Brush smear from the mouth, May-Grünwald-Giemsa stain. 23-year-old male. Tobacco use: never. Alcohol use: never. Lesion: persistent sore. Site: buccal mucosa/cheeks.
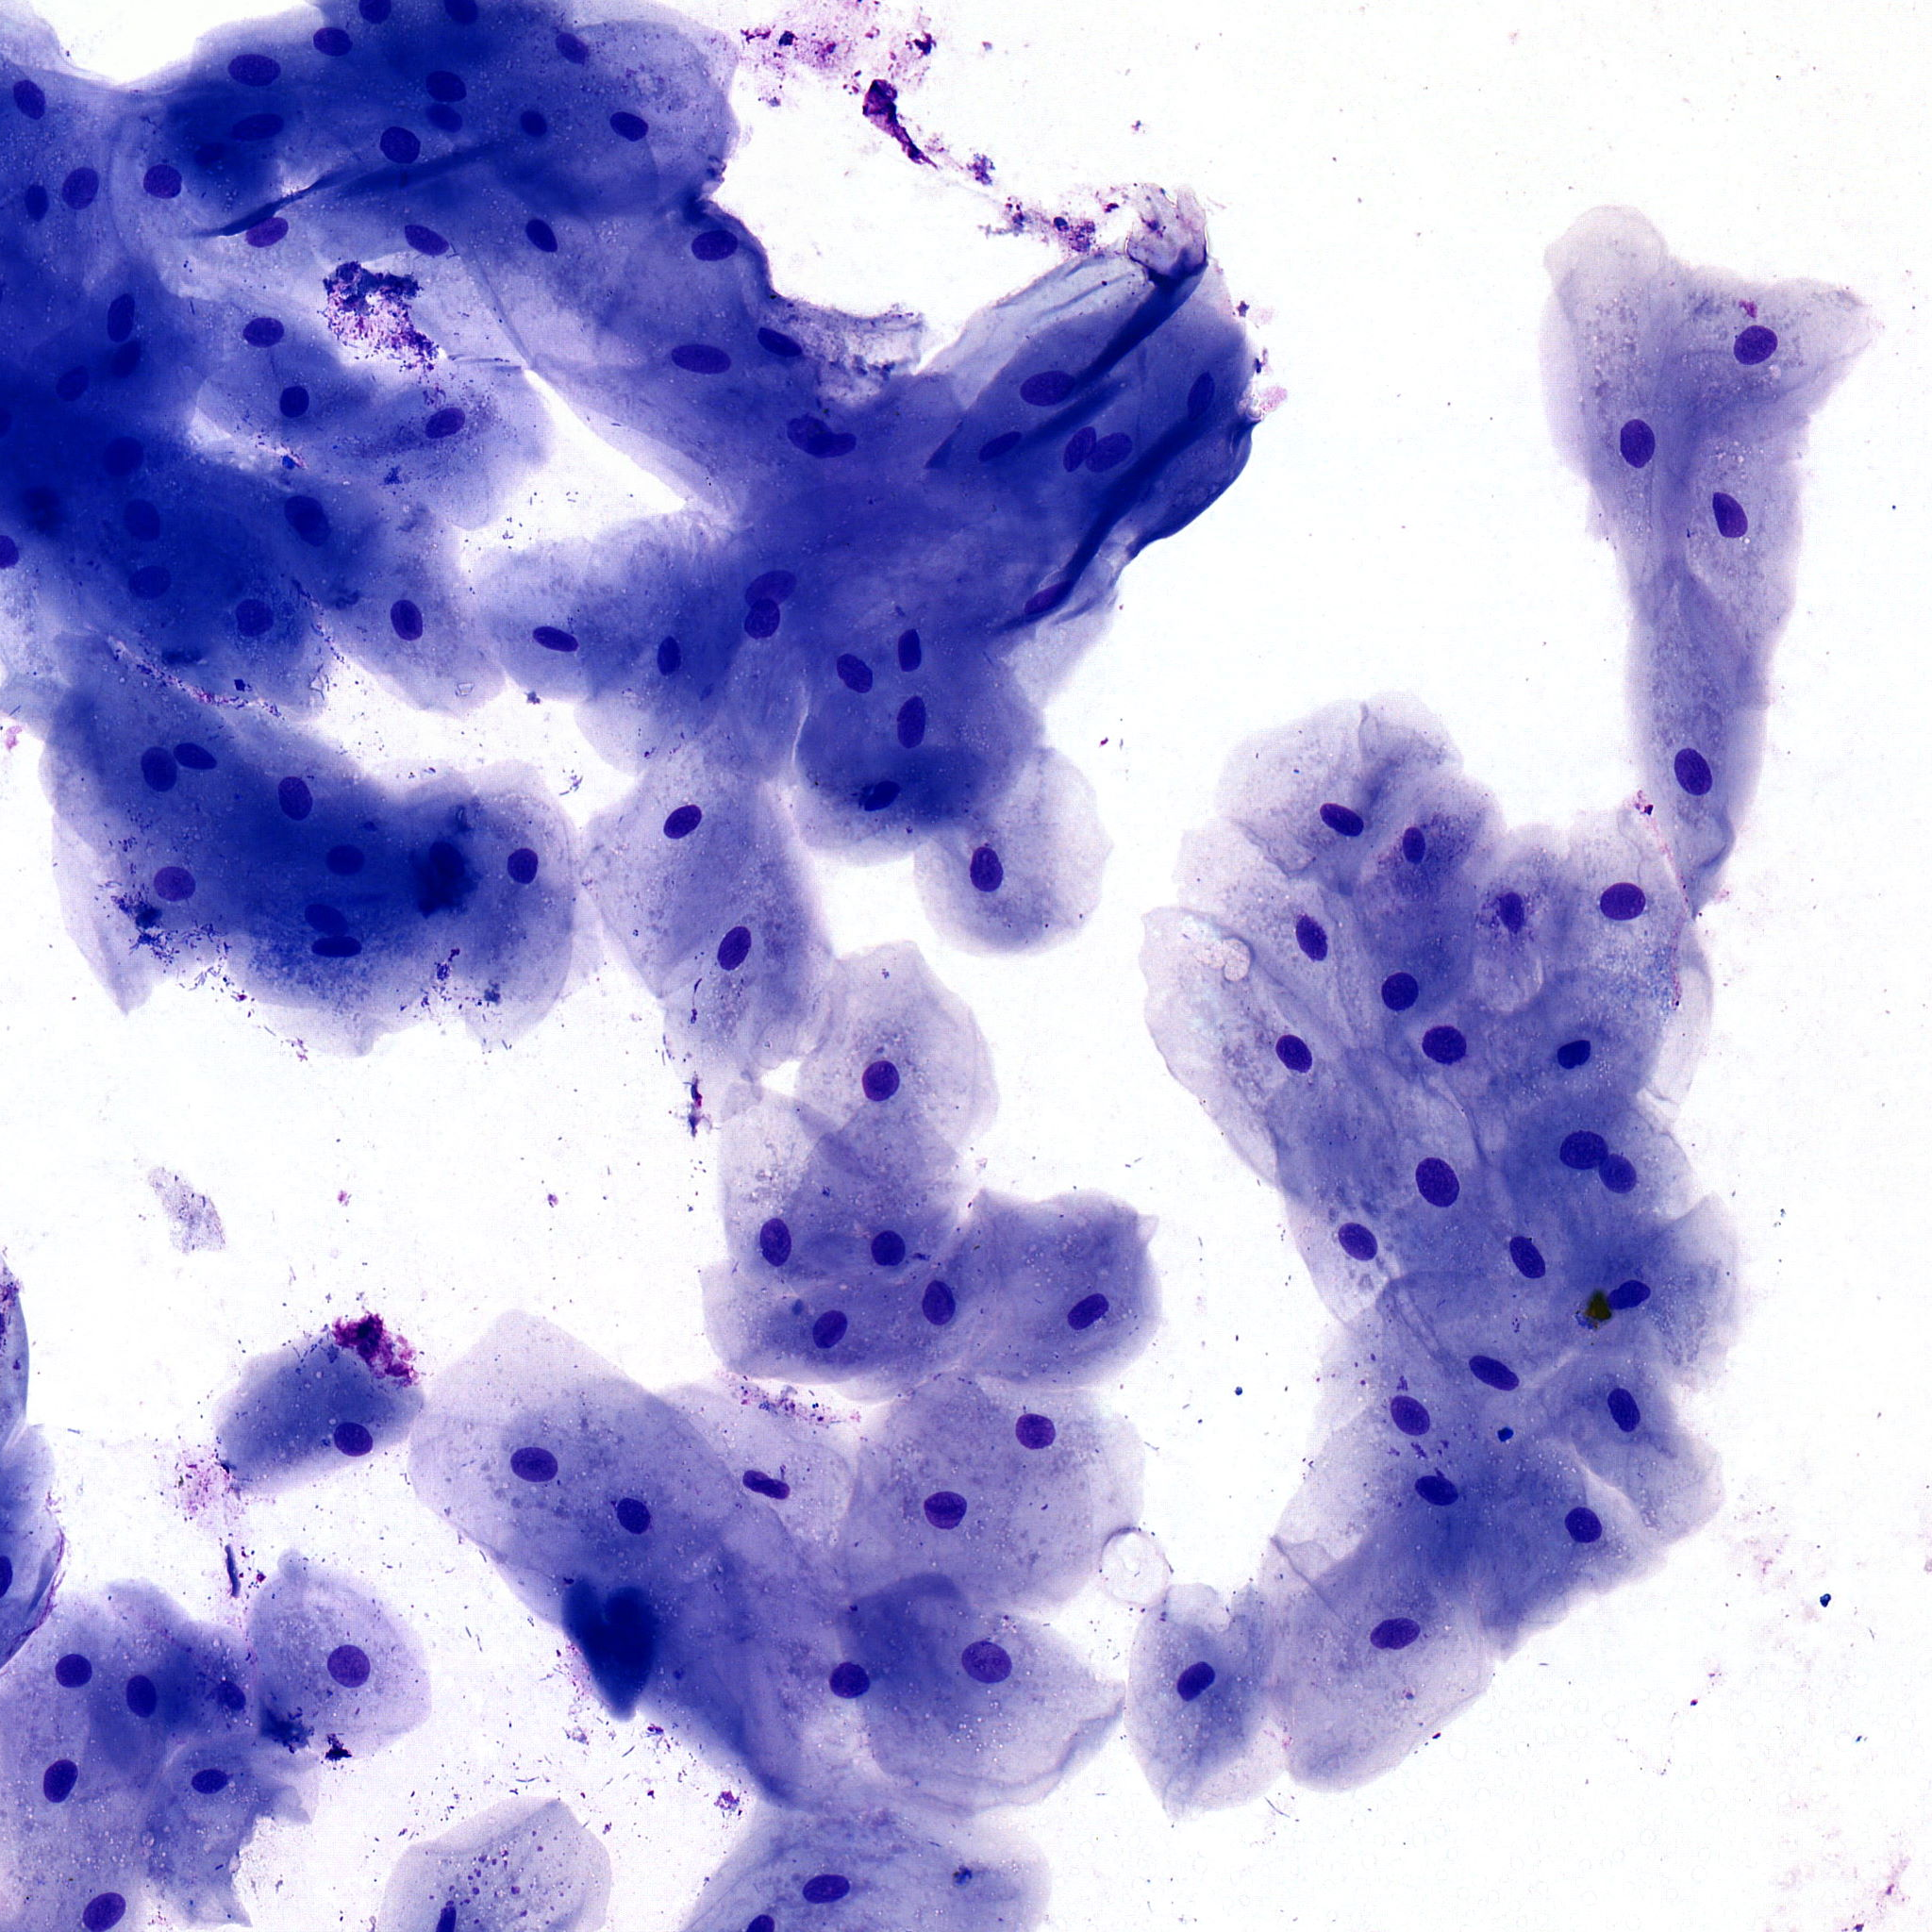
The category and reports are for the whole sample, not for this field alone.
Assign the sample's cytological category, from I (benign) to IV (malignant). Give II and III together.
Category I: benign squamous cells without atypia.
Patient's initial cytology report: Normal.
Review of this slide: NILM.
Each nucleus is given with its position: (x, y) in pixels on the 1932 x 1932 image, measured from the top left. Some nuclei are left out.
Nuclei: (375, 12); (461, 12); (332, 41); (572, 48); (254, 70); (445, 86); (29, 99); (444, 118); (533, 123); (629, 126); (257, 126); (400, 145); (162, 180); (80, 188); (36, 202); (267, 232); (541, 235); (426, 240); (715, 244); (121, 318); (263, 332); (780, 342); (1756, 344); (126, 358); (700, 358); (73, 383); (1048, 388); (1201, 396); (294, 401); (445, 423); (810, 435); (1637, 442); (1000, 446); (123, 457); (1730, 515); (141, 520); (307, 520); (9, 551); (149, 583); (771, 591); (254, 618); (407, 619); (762, 623); (555, 639); (909, 650); (669, 655); (854, 673); (911, 722); (194, 756); (159, 769); (1693, 771); (880, 795); (295, 799); (1341, 819); (682, 821); (1413, 845); (344, 860); (522, 866); (986, 868); (174, 883); (1622, 901); (1510, 912); (325, 920); (1311, 938); (734, 948); (1399, 991); (1444, 1044); (1294, 1053); (1574, 1054); (881, 1081); (1583, 1150); (1618, 1173); (1436, 1182); (1357, 1241); (775, 1242); (888, 1248); (1527, 1257); (1629, 1295); (939, 1303); (1088, 1311); (830, 1329); (1493, 1373); (1624, 1409); (1409, 1415); (1035, 1431); (352, 1439); (534, 1464); (1437, 1489); (945, 1510); (633, 1516); (1583, 1524); (1395, 1633); (986, 1661); (349, 1666); (73, 1670); (849, 1679); (1195, 1681); (142, 1696); (60, 1781); (210, 1781); (825, 1889); (104, 1911); (760, 1922)